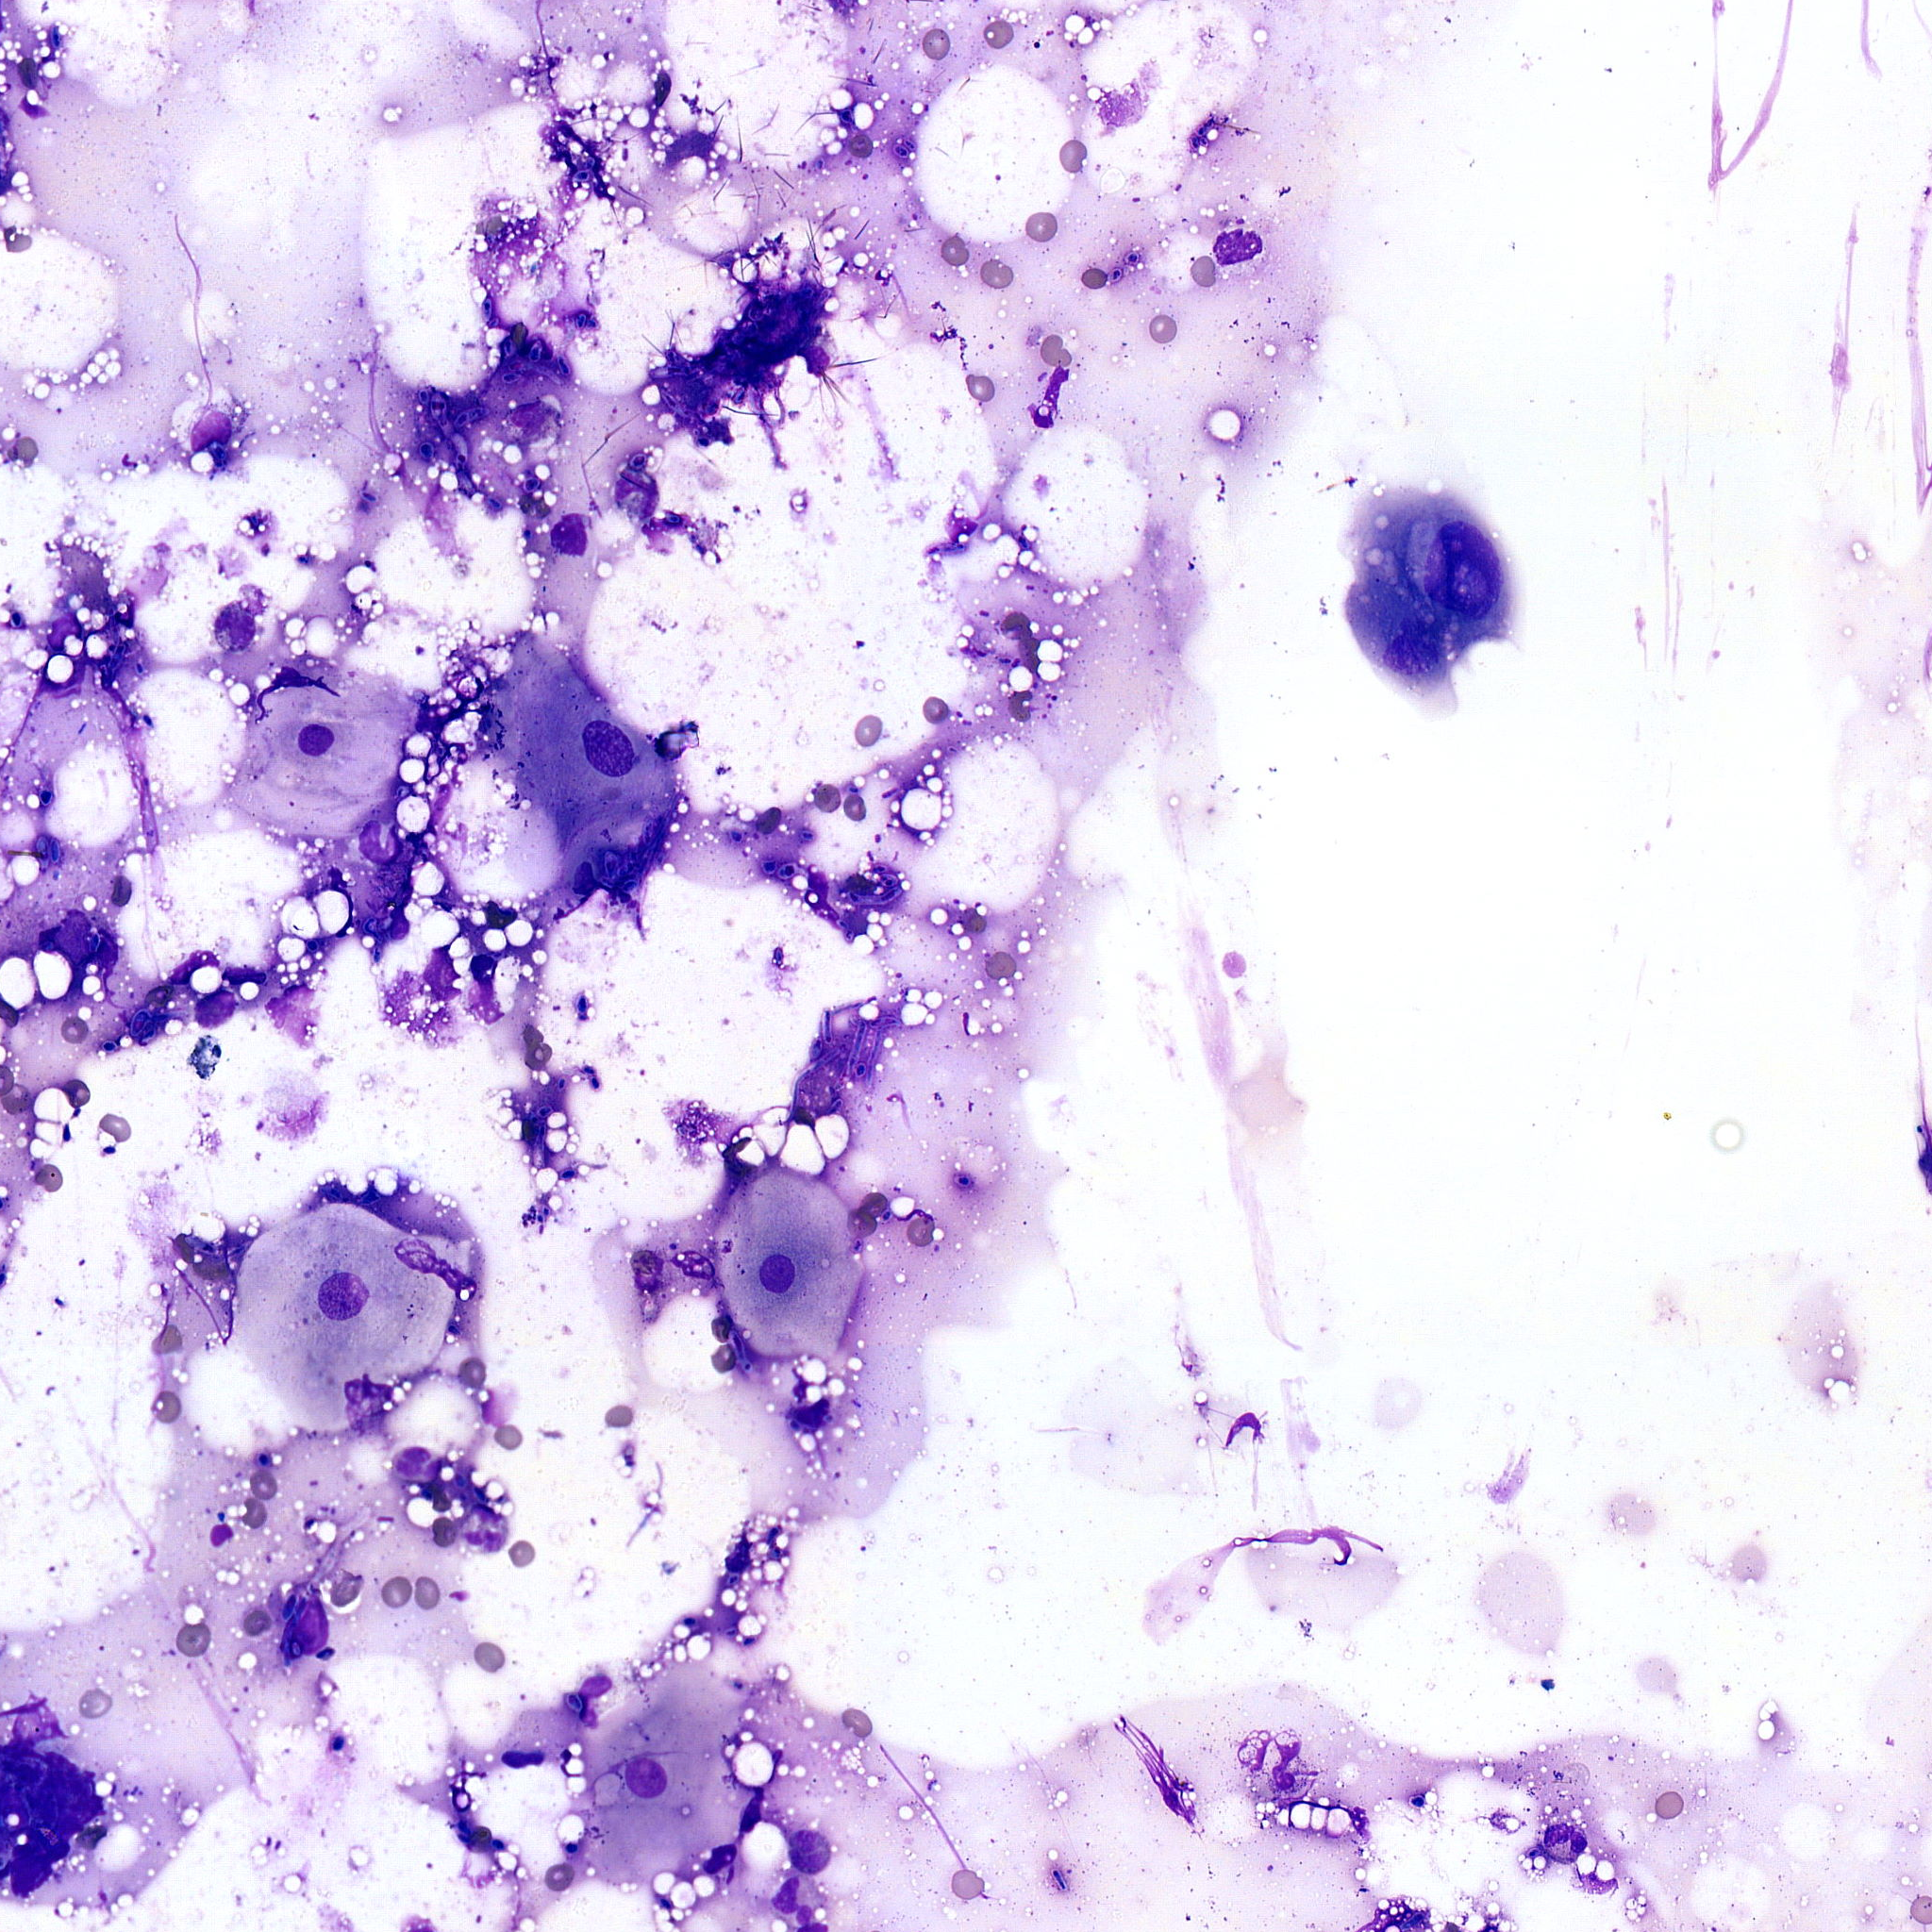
Oral brush cytology, May-Grünwald-Giemsa stain.
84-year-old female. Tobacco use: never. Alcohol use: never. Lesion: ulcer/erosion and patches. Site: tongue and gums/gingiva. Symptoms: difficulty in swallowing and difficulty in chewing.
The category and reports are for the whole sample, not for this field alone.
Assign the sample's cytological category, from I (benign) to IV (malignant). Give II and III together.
Category II or III: mild changes up to atypical or suspicious cells, not definitely malignant.
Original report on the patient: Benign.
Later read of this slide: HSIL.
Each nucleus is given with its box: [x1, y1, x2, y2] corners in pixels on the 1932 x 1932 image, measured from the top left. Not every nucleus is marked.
Nuclei: [1213, 231, 1262, 265]; [511, 408, 544, 427]; [191, 411, 231, 453]; [552, 512, 587, 557]; [297, 723, 335, 757]; [581, 720, 638, 777]; [756, 808, 781, 835]; [195, 991, 237, 1027]; [758, 1253, 795, 1293]; [317, 1272, 369, 1321]; [299, 1597, 329, 1654]; [11, 1706, 41, 1741]; [623, 1756, 668, 1798]; [467, 1825, 491, 1853]; [1542, 1823, 1587, 1864]; [787, 1831, 828, 1874]